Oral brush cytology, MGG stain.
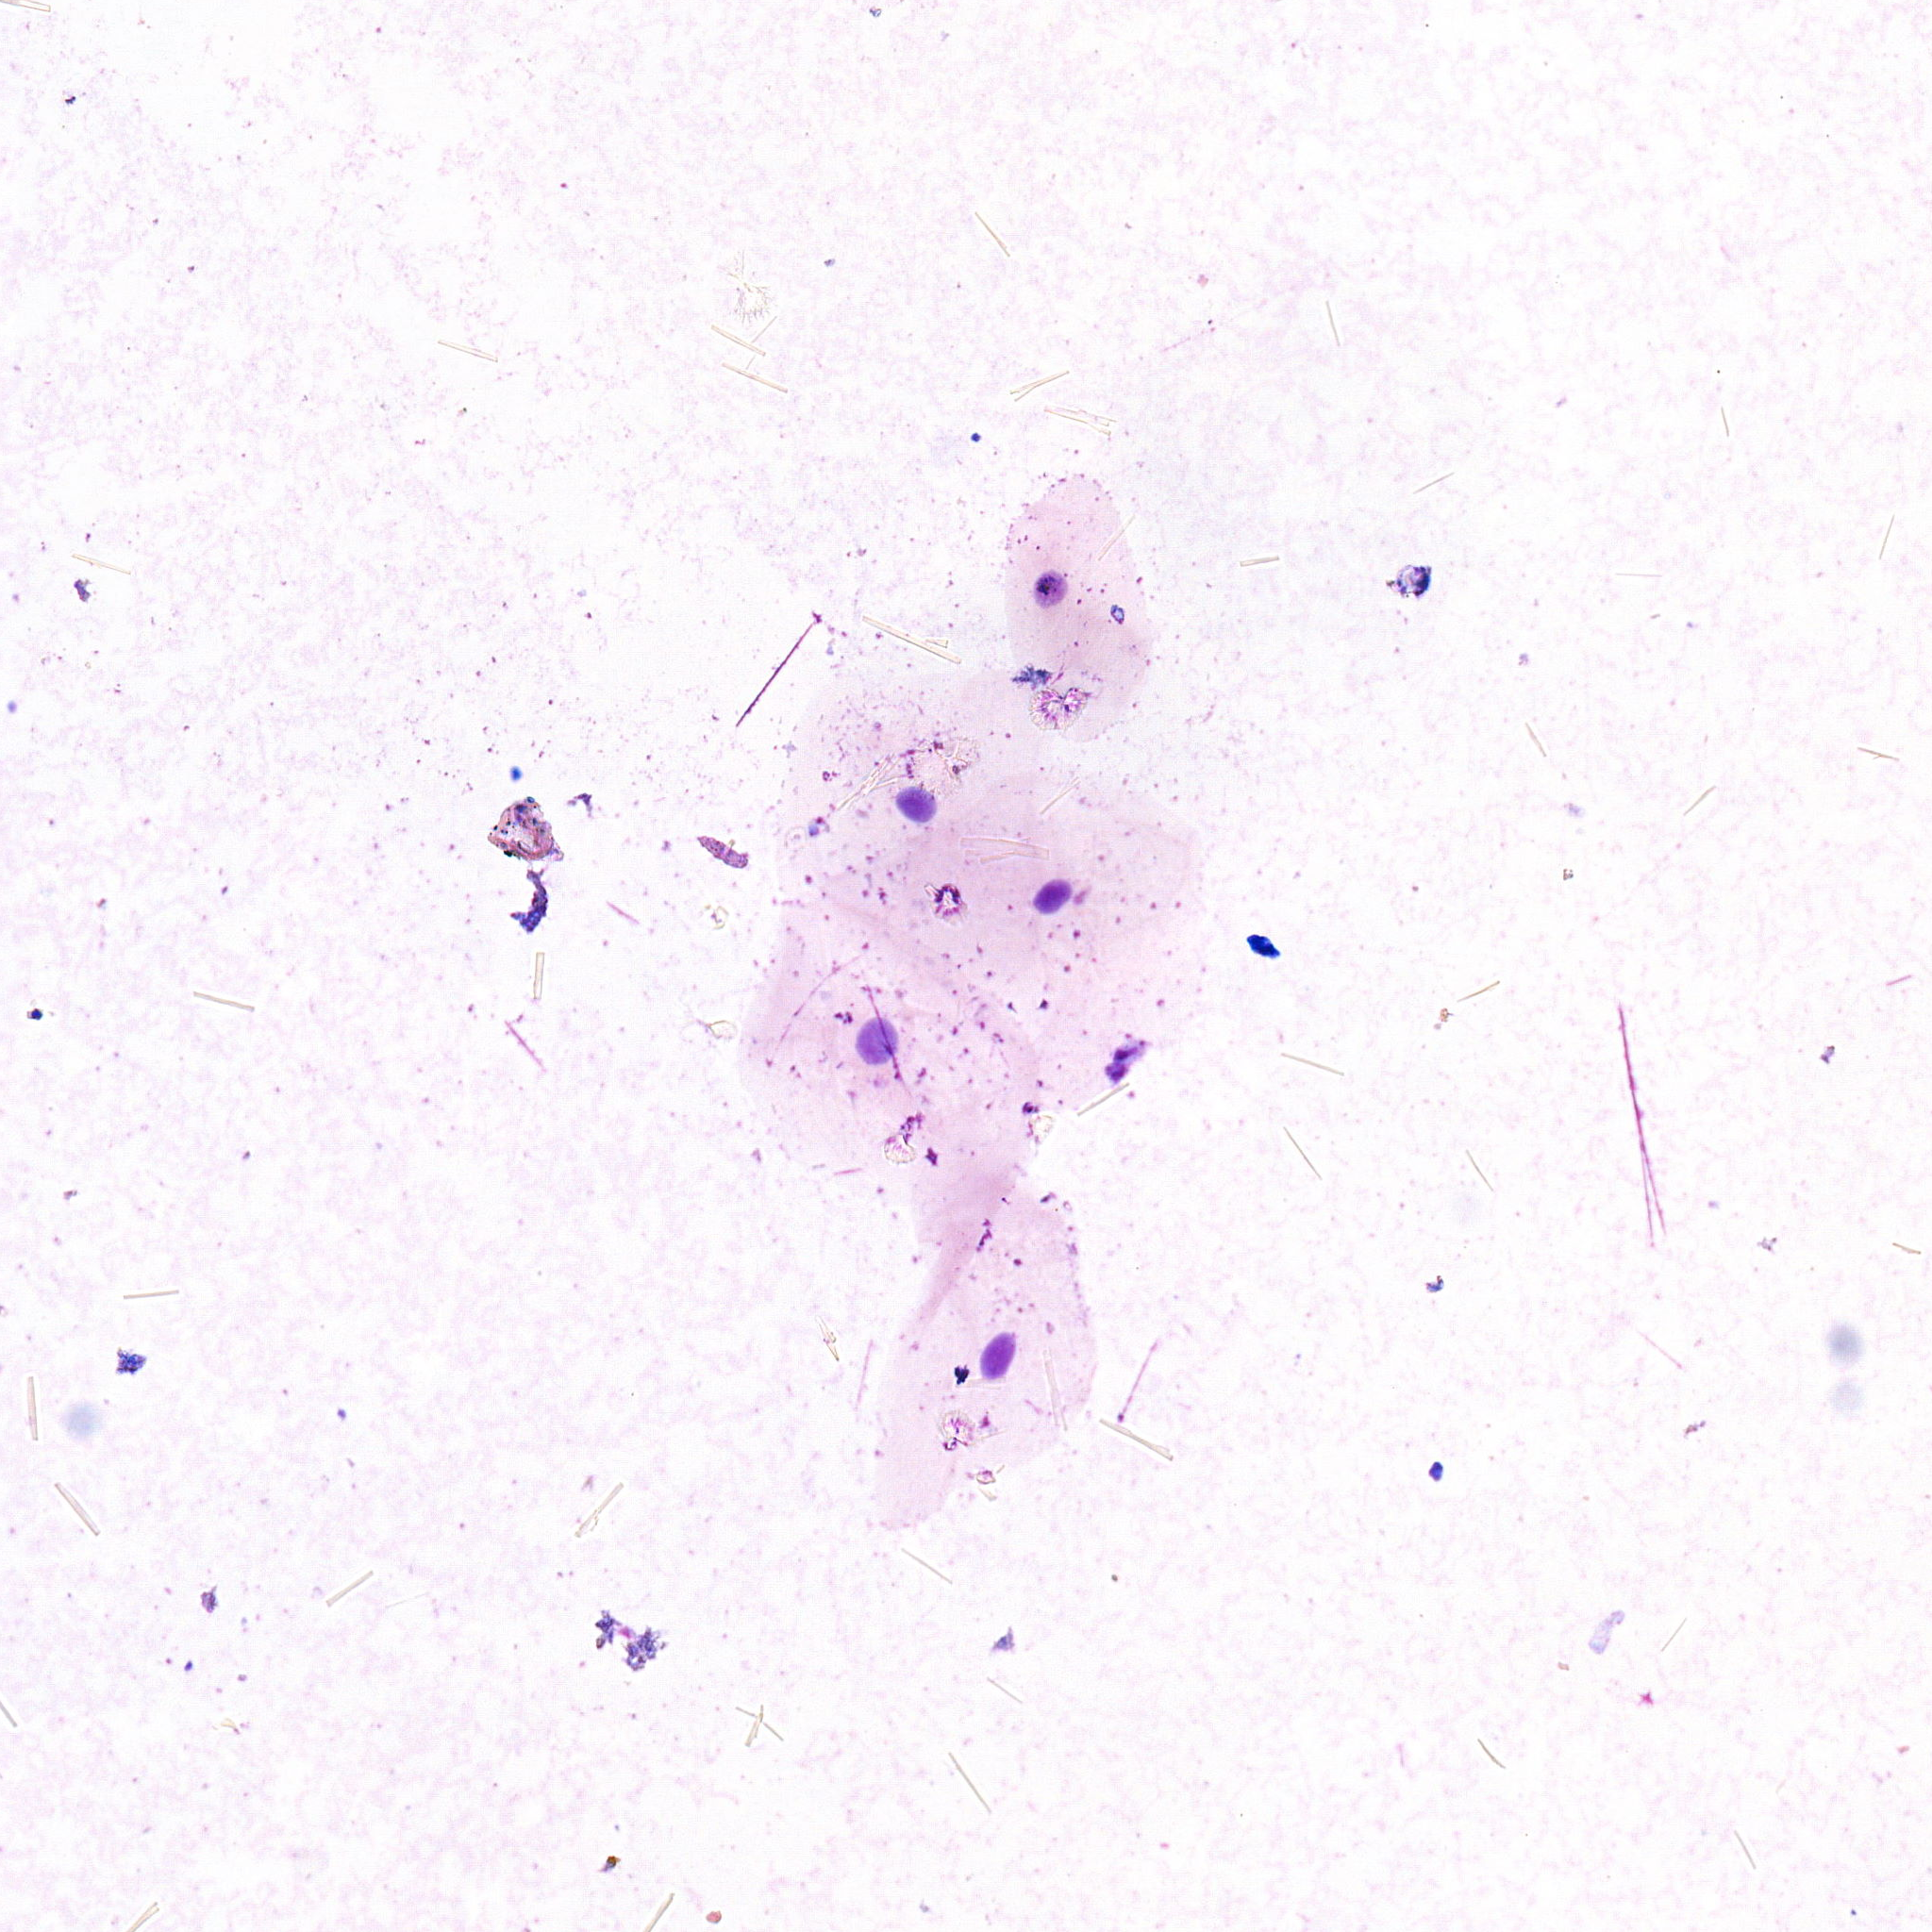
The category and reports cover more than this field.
The sample was graded category I on a scale from I to IV: benign squamous cells without atypia.
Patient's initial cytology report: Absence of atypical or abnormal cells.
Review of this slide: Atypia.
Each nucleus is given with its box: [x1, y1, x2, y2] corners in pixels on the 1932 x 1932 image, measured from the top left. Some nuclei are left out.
Nuclei: [1032, 572, 1068, 608]; [896, 786, 938, 824]; [1035, 878, 1072, 915]; [857, 1016, 898, 1064]; [981, 1332, 1016, 1381]